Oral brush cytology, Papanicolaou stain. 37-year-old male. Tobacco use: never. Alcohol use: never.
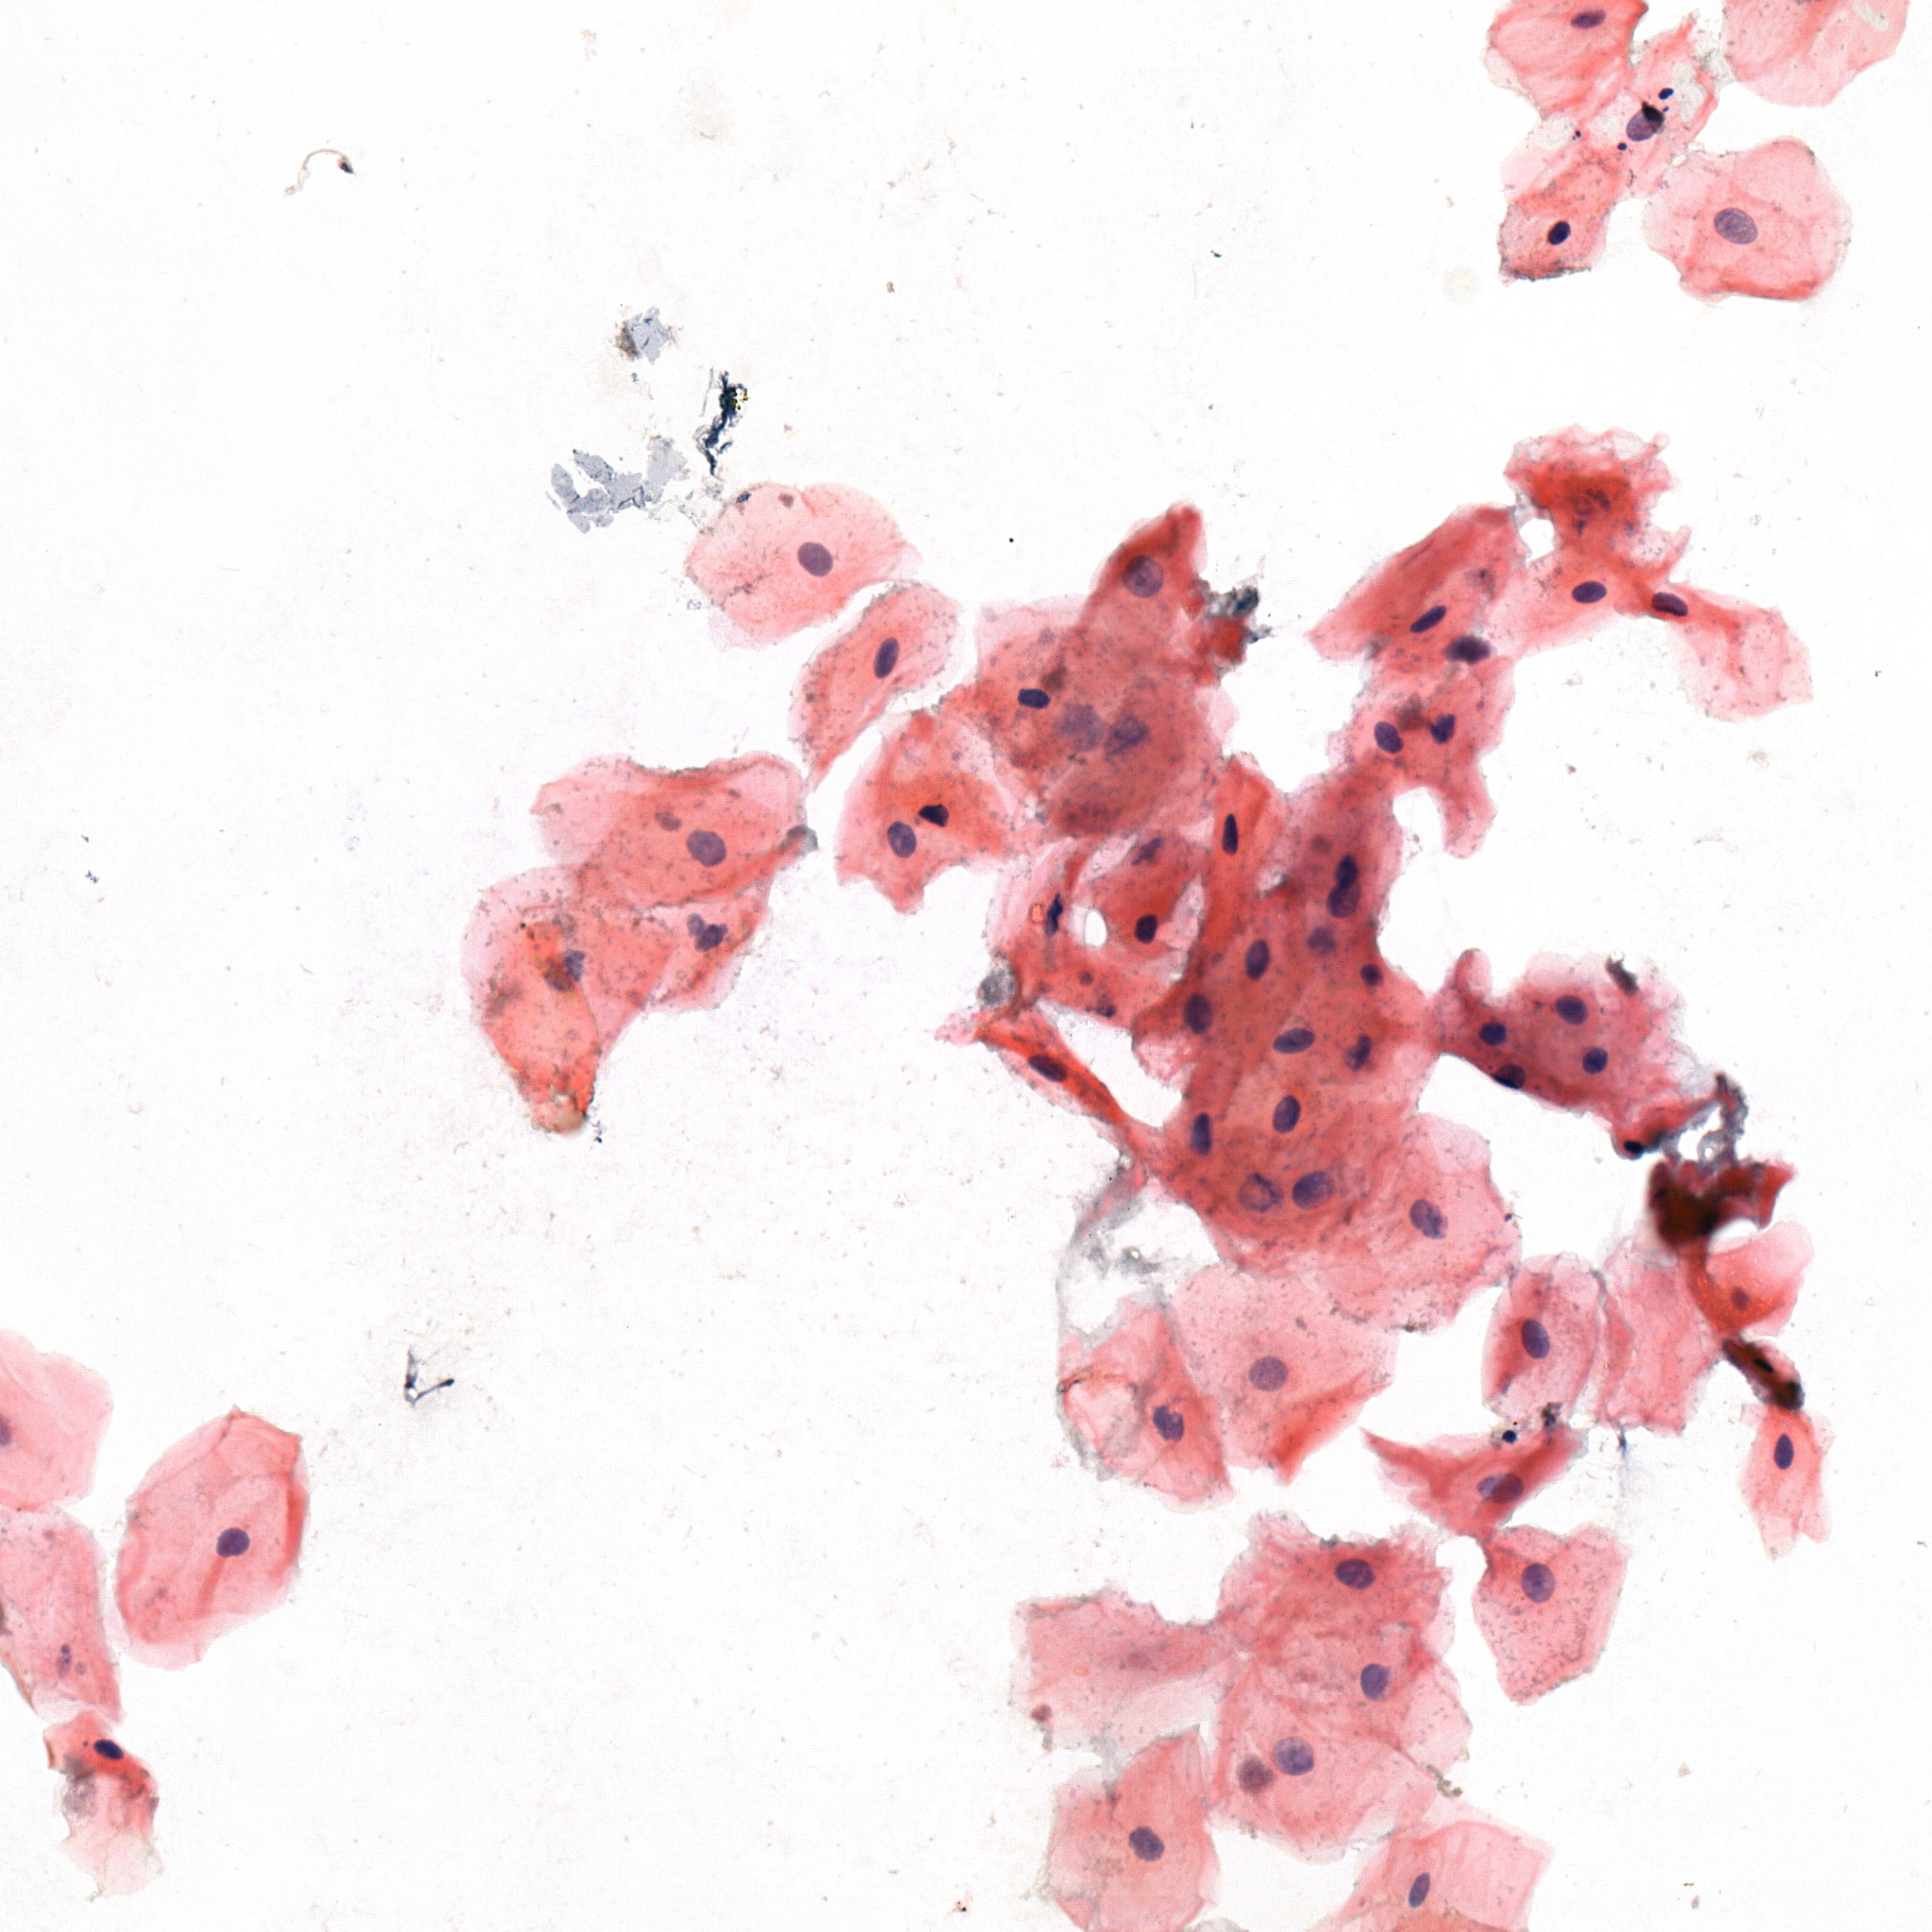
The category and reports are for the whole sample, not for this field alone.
Sample category I (scale I to IV): benign squamous cells without atypia.
First report, for the patient: Superficial squamous epithelial cells in an amorphous background.
Second report, for this slide: NILM.
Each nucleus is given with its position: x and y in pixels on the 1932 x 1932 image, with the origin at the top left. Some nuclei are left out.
Nuclei: x=1588, y=18; x=1644, y=124; x=1736, y=226; x=1558, y=233; x=815, y=558; x=1143, y=576; x=1589, y=592; x=1669, y=605; x=1428, y=619; x=1468, y=649; x=886, y=658; x=1081, y=728; x=1388, y=737; x=1229, y=834; x=901, y=839; x=706, y=848; x=1344, y=886; x=1146, y=929; x=1257, y=959; x=1571, y=1009; x=1198, y=1013; x=1492, y=1033; x=1293, y=1040; x=1358, y=1052; x=1595, y=1060; x=1047, y=1068; x=1508, y=1076; x=1286, y=1113; x=1200, y=1133; x=1313, y=1190; x=1427, y=1218; x=1535, y=1339; x=1268, y=1373; x=1168, y=1423; x=1783, y=1451; x=1500, y=1489; x=233, y=1542; x=1354, y=1573; x=1537, y=1582; x=1375, y=1682; x=108, y=1749; x=1293, y=1756; x=1256, y=1775; x=1146, y=1843; x=1419, y=1890